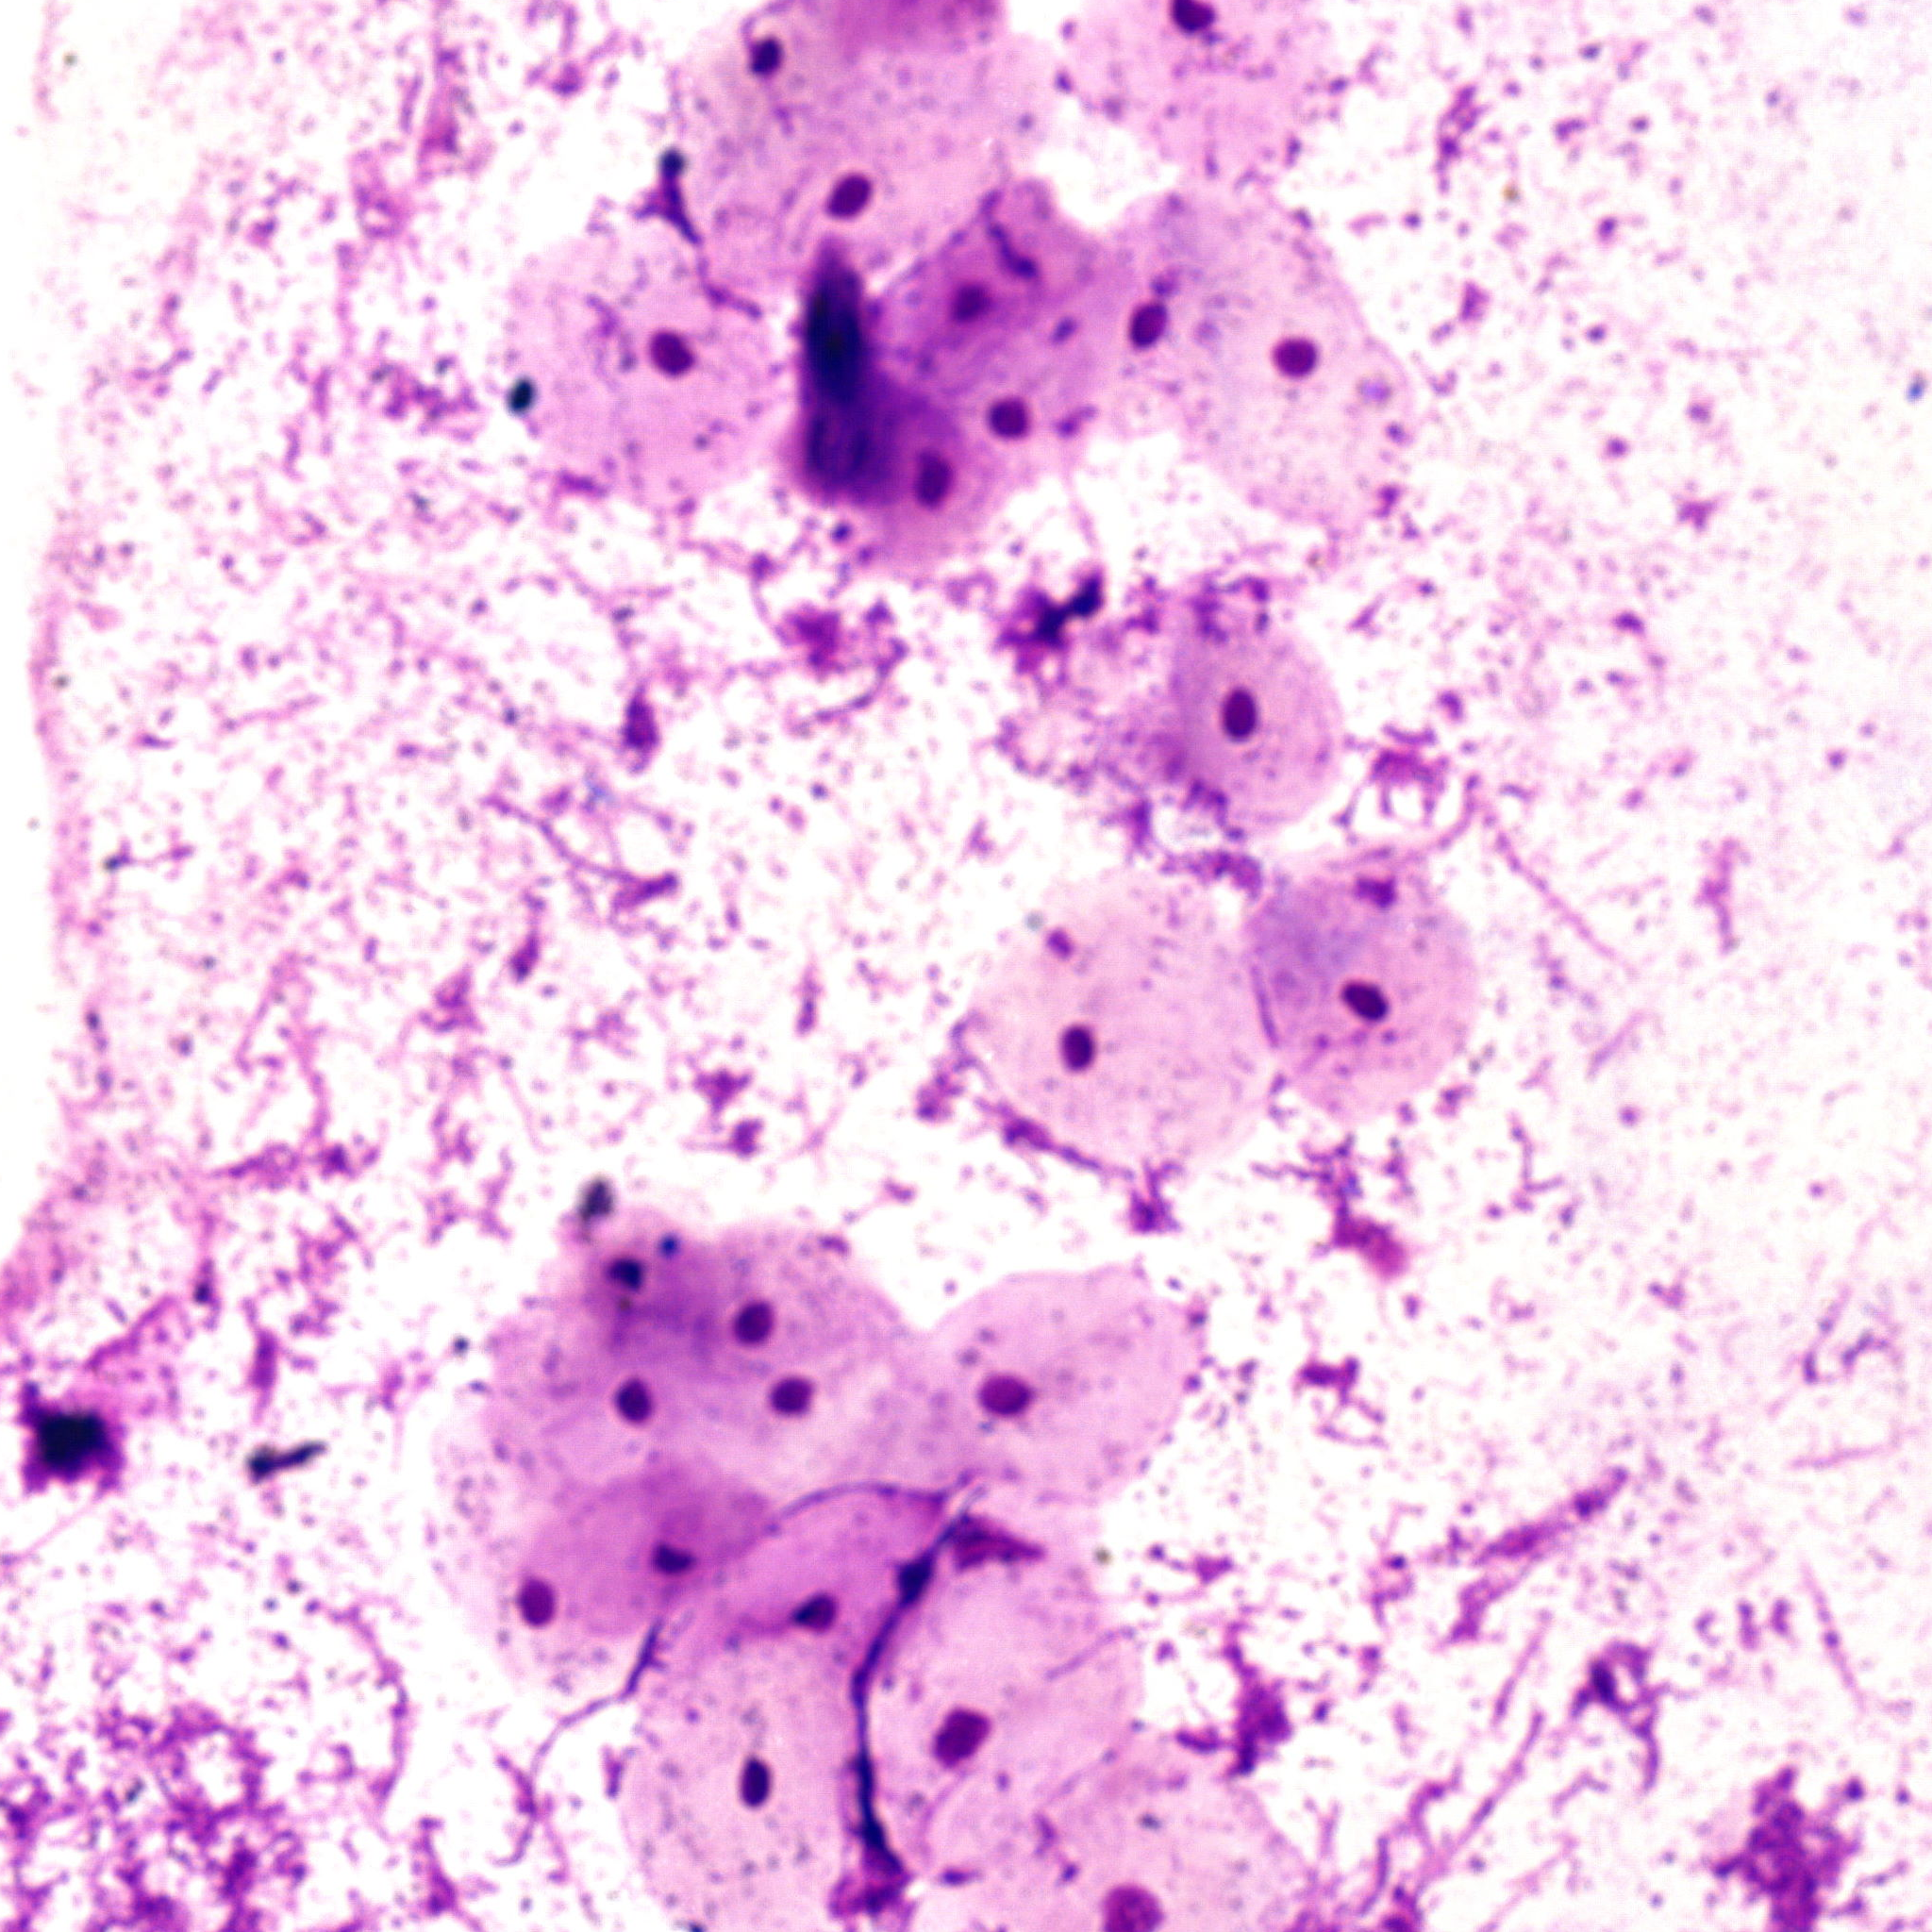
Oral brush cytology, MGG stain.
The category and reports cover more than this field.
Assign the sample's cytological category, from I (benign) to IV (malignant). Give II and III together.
Category II or III: changes from mild to suspicious, short of a definite malignant diagnosis.
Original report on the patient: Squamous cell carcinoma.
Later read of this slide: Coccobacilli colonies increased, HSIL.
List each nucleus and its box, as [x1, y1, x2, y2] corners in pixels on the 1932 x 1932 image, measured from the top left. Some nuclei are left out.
Nuclei: [1172, 0, 1216, 29]; [753, 40, 781, 72]; [826, 174, 871, 218]; [953, 283, 992, 319]; [1129, 305, 1165, 345]; [652, 334, 693, 373]; [1269, 335, 1323, 381]; [990, 398, 1031, 438]; [917, 458, 953, 504]; [1222, 686, 1258, 737]; [1338, 979, 1389, 1022]; [1058, 1022, 1095, 1072]; [734, 1299, 774, 1344]; [978, 1372, 1030, 1414]; [770, 1375, 811, 1413]; [614, 1377, 652, 1424]; [654, 1544, 691, 1572]; [513, 1575, 558, 1627]; [795, 1597, 834, 1630]; [937, 1713, 990, 1765]; [741, 1758, 769, 1806]; [1102, 1882, 1165, 1931]